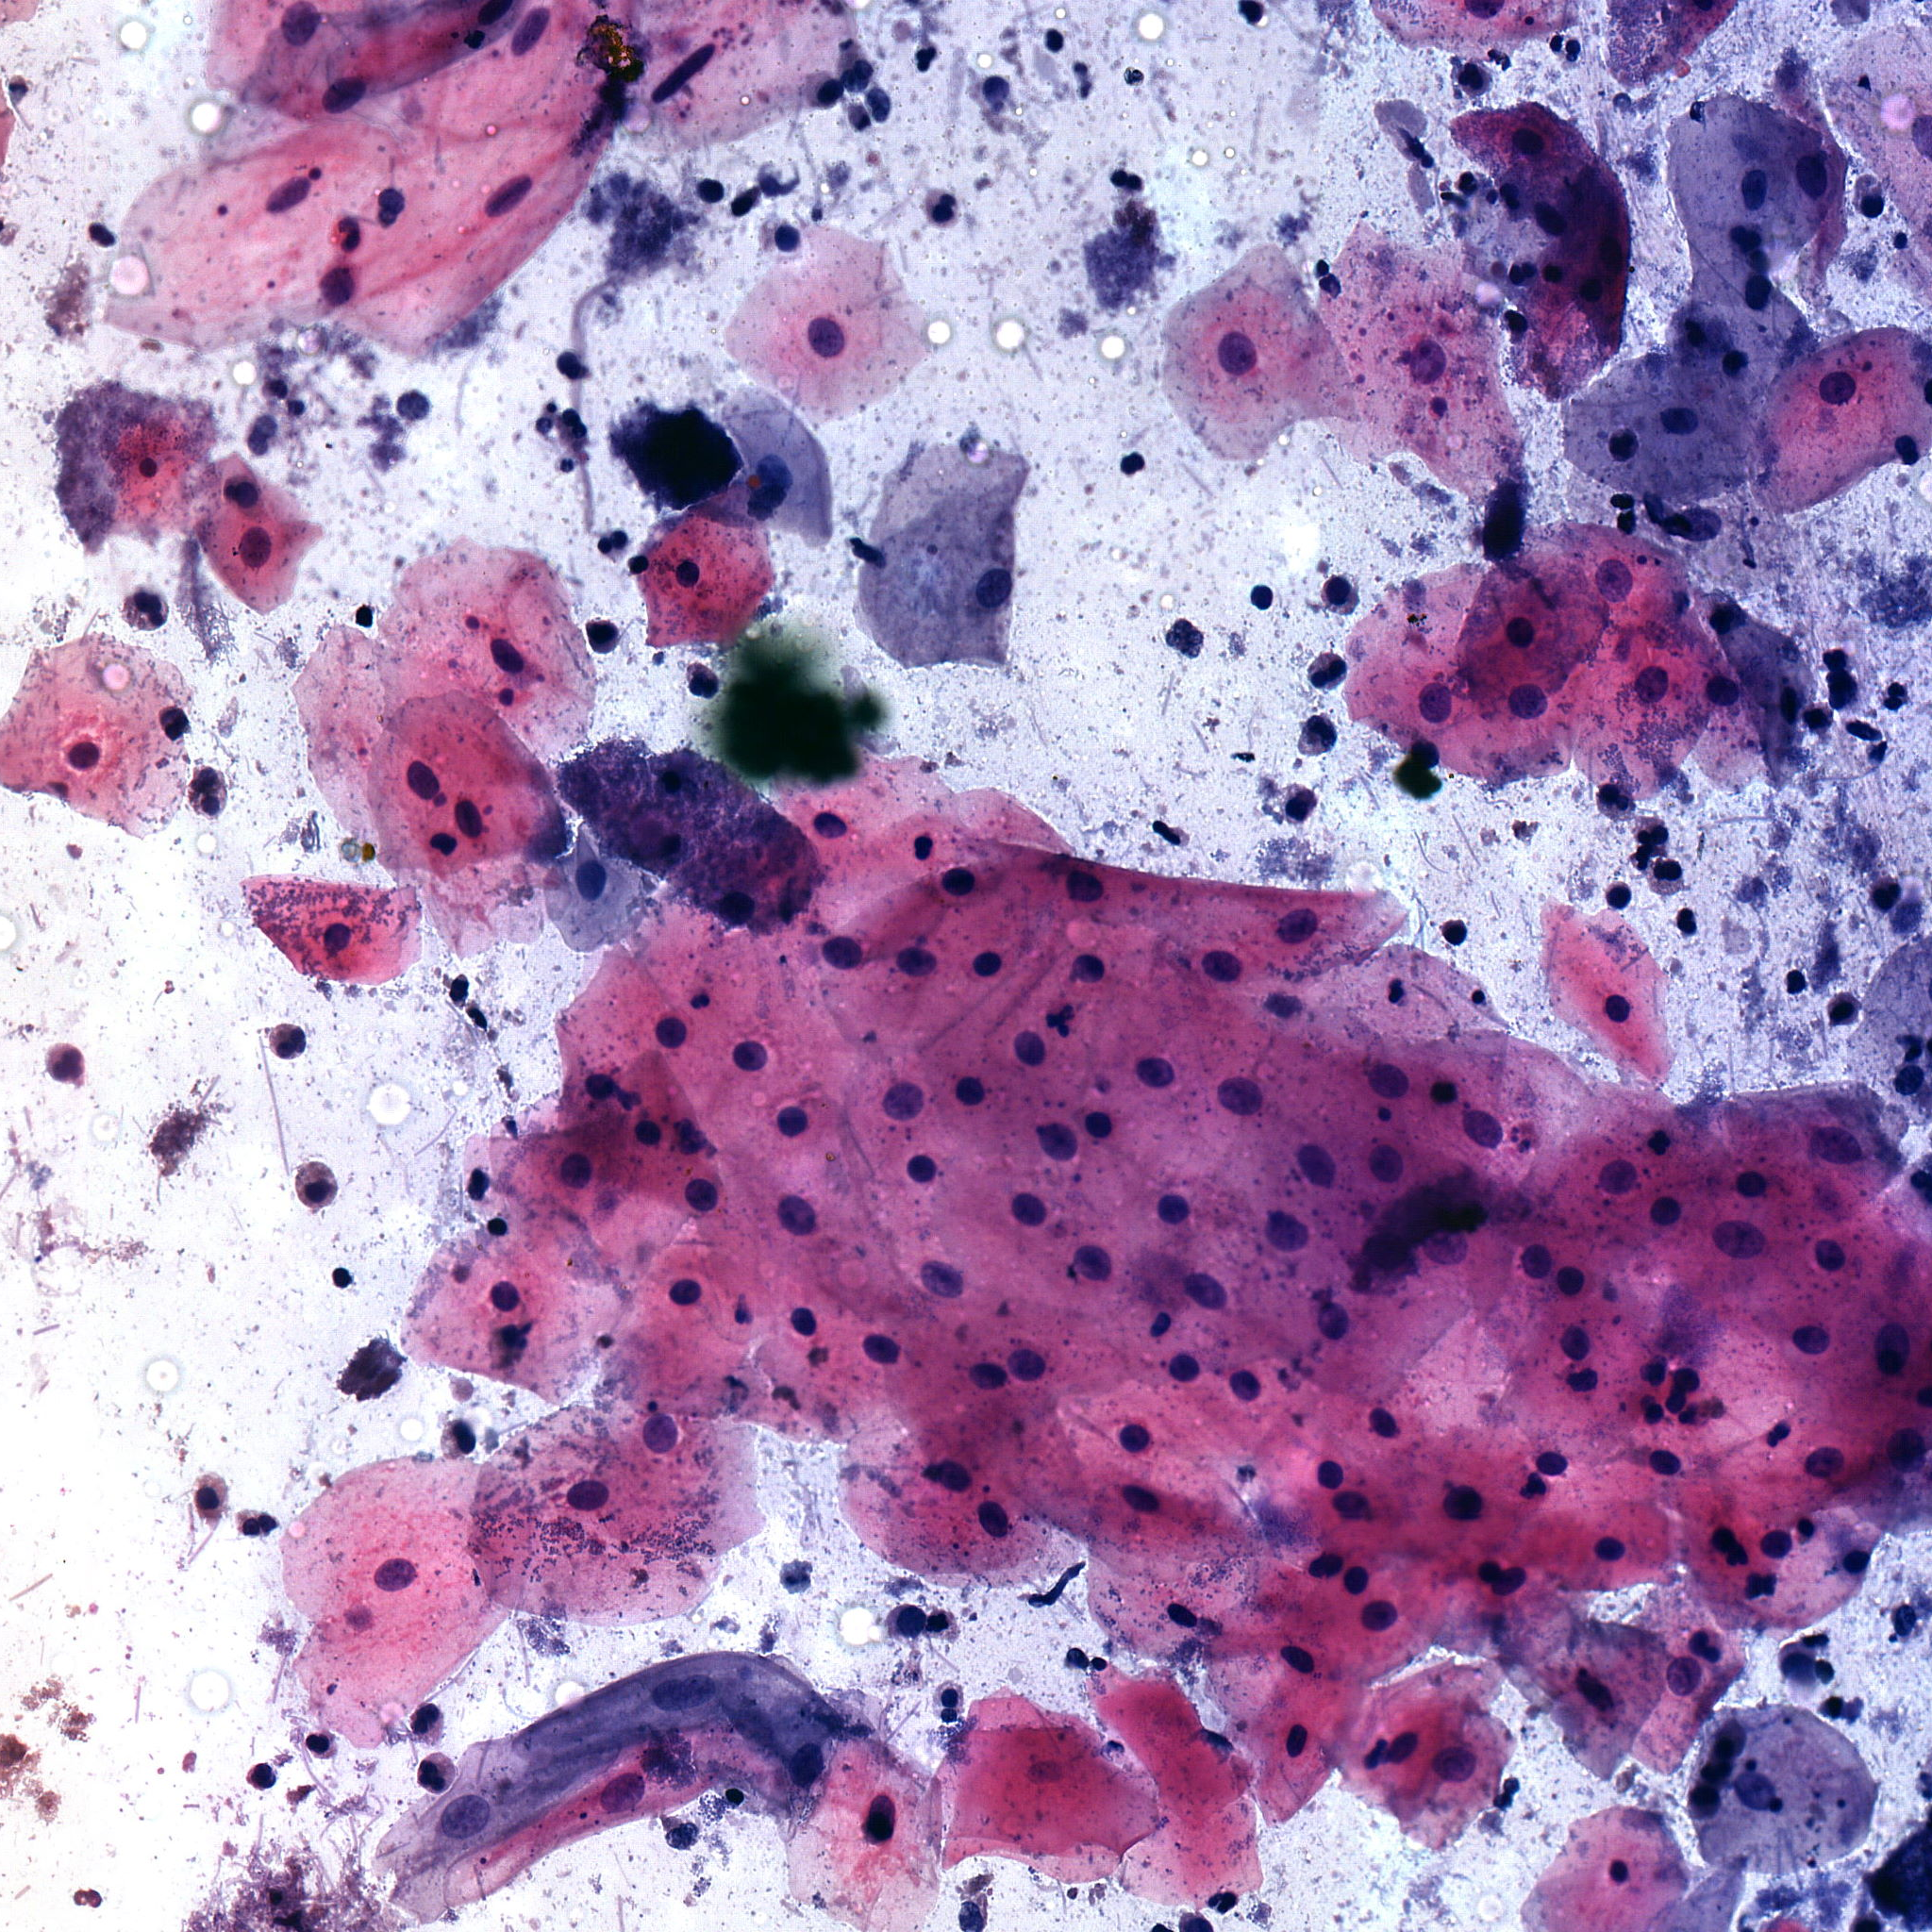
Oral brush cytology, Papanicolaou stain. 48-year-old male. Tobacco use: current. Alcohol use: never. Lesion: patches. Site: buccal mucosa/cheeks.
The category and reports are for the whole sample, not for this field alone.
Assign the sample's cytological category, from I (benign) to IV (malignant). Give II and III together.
Category I: benign squamous cells without atypia.
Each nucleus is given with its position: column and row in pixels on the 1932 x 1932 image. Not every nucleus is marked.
Nuclei: column 1484, row 9; column 494, row 13; column 302, row 23; column 531, row 32; column 345, row 96; column 1528, row 142; column 1813, row 176; column 1754, row 190; column 287, row 195; column 508, row 196; column 1550, row 218; column 1611, row 256; column 335, row 287; column 1758, row 293; column 825, row 338; column 1237, row 353; column 1428, row 363; column 1735, row 364; column 1838, row 388; column 1680, row 422; column 1624, row 446; column 256, row 548; column 688, row 575; column 1615, row 581; column 1520, row 633; column 507, row 656; column 1652, row 684; column 1722, row 691; column 1528, row 701; column 1434, row 702; column 1790, row 705; column 85, row 757; column 422, row 781; column 470, row 820; column 829, row 826; column 591, row 881; column 958, row 883; column 1084, row 886; column 736, row 908; column 1298, row 927; column 337, row 939; column 843, row 954; column 916, row 962; column 987, row 964; column 1222, row 966; column 1088, row 969; column 1283, row 1005; column 672, row 1033; column 1029, row 1049; column 750, row 1056; column 1155, row 1073; column 1388, row 1081; column 599, row 1088; column 970, row 1091; column 1239, row 1097; column 903, row 1100; column 792, row 1121; column 1098, row 1125; column 1482, row 1130; column 648, row 1133; column 1057, row 1143; column 1837, row 1146; column 1385, row 1164; column 1318, row 1168; column 922, row 1169; column 577, row 1171; column 1619, row 1178; column 1752, row 1183; column 701, row 1195; column 1173, row 1209; column 1029, row 1210; column 1666, row 1211; column 796, row 1216; column 1287, row 1233; column 1737, row 1239; column 1831, row 1255; column 1536, row 1262; column 1093, row 1264; column 942, row 1279; column 1571, row 1281; column 685, row 1291; column 1206, row 1291; column 505, row 1298; column 804, row 1322; column 1333, row 1322; column 1810, row 1340; column 1575, row 1343; column 882, row 1350; column 1026, row 1365; column 1183, row 1368; column 989, row 1377; column 1245, row 1387; column 1382, row 1423; column 660, row 1435; column 1133, row 1439; column 1907, row 1452; column 1666, row 1463; column 1825, row 1463; column 1551, row 1464; column 1330, row 1476; column 947, row 1476; column 587, row 1496; column 1140, row 1499; column 1463, row 1503; column 1348, row 1506; column 994, row 1519; column 1776, row 1546; column 1611, row 1550; column 1325, row 1566; column 1490, row 1572; column 396, row 1575; column 1356, row 1580; column 1183, row 1616; column 1379, row 1616; column 1297, row 1660; column 1685, row 1676; column 1595, row 1689; column 1296, row 1741; column 1402, row 1748; column 1454, row 1764; column 807, row 1766; column 1044, row 1772; column 1755, row 1790; column 622, row 1795; column 881, row 1816; column 465, row 1817; column 1618, row 1871
Original report on the patient: Normal.
Later read of this slide: NILM.